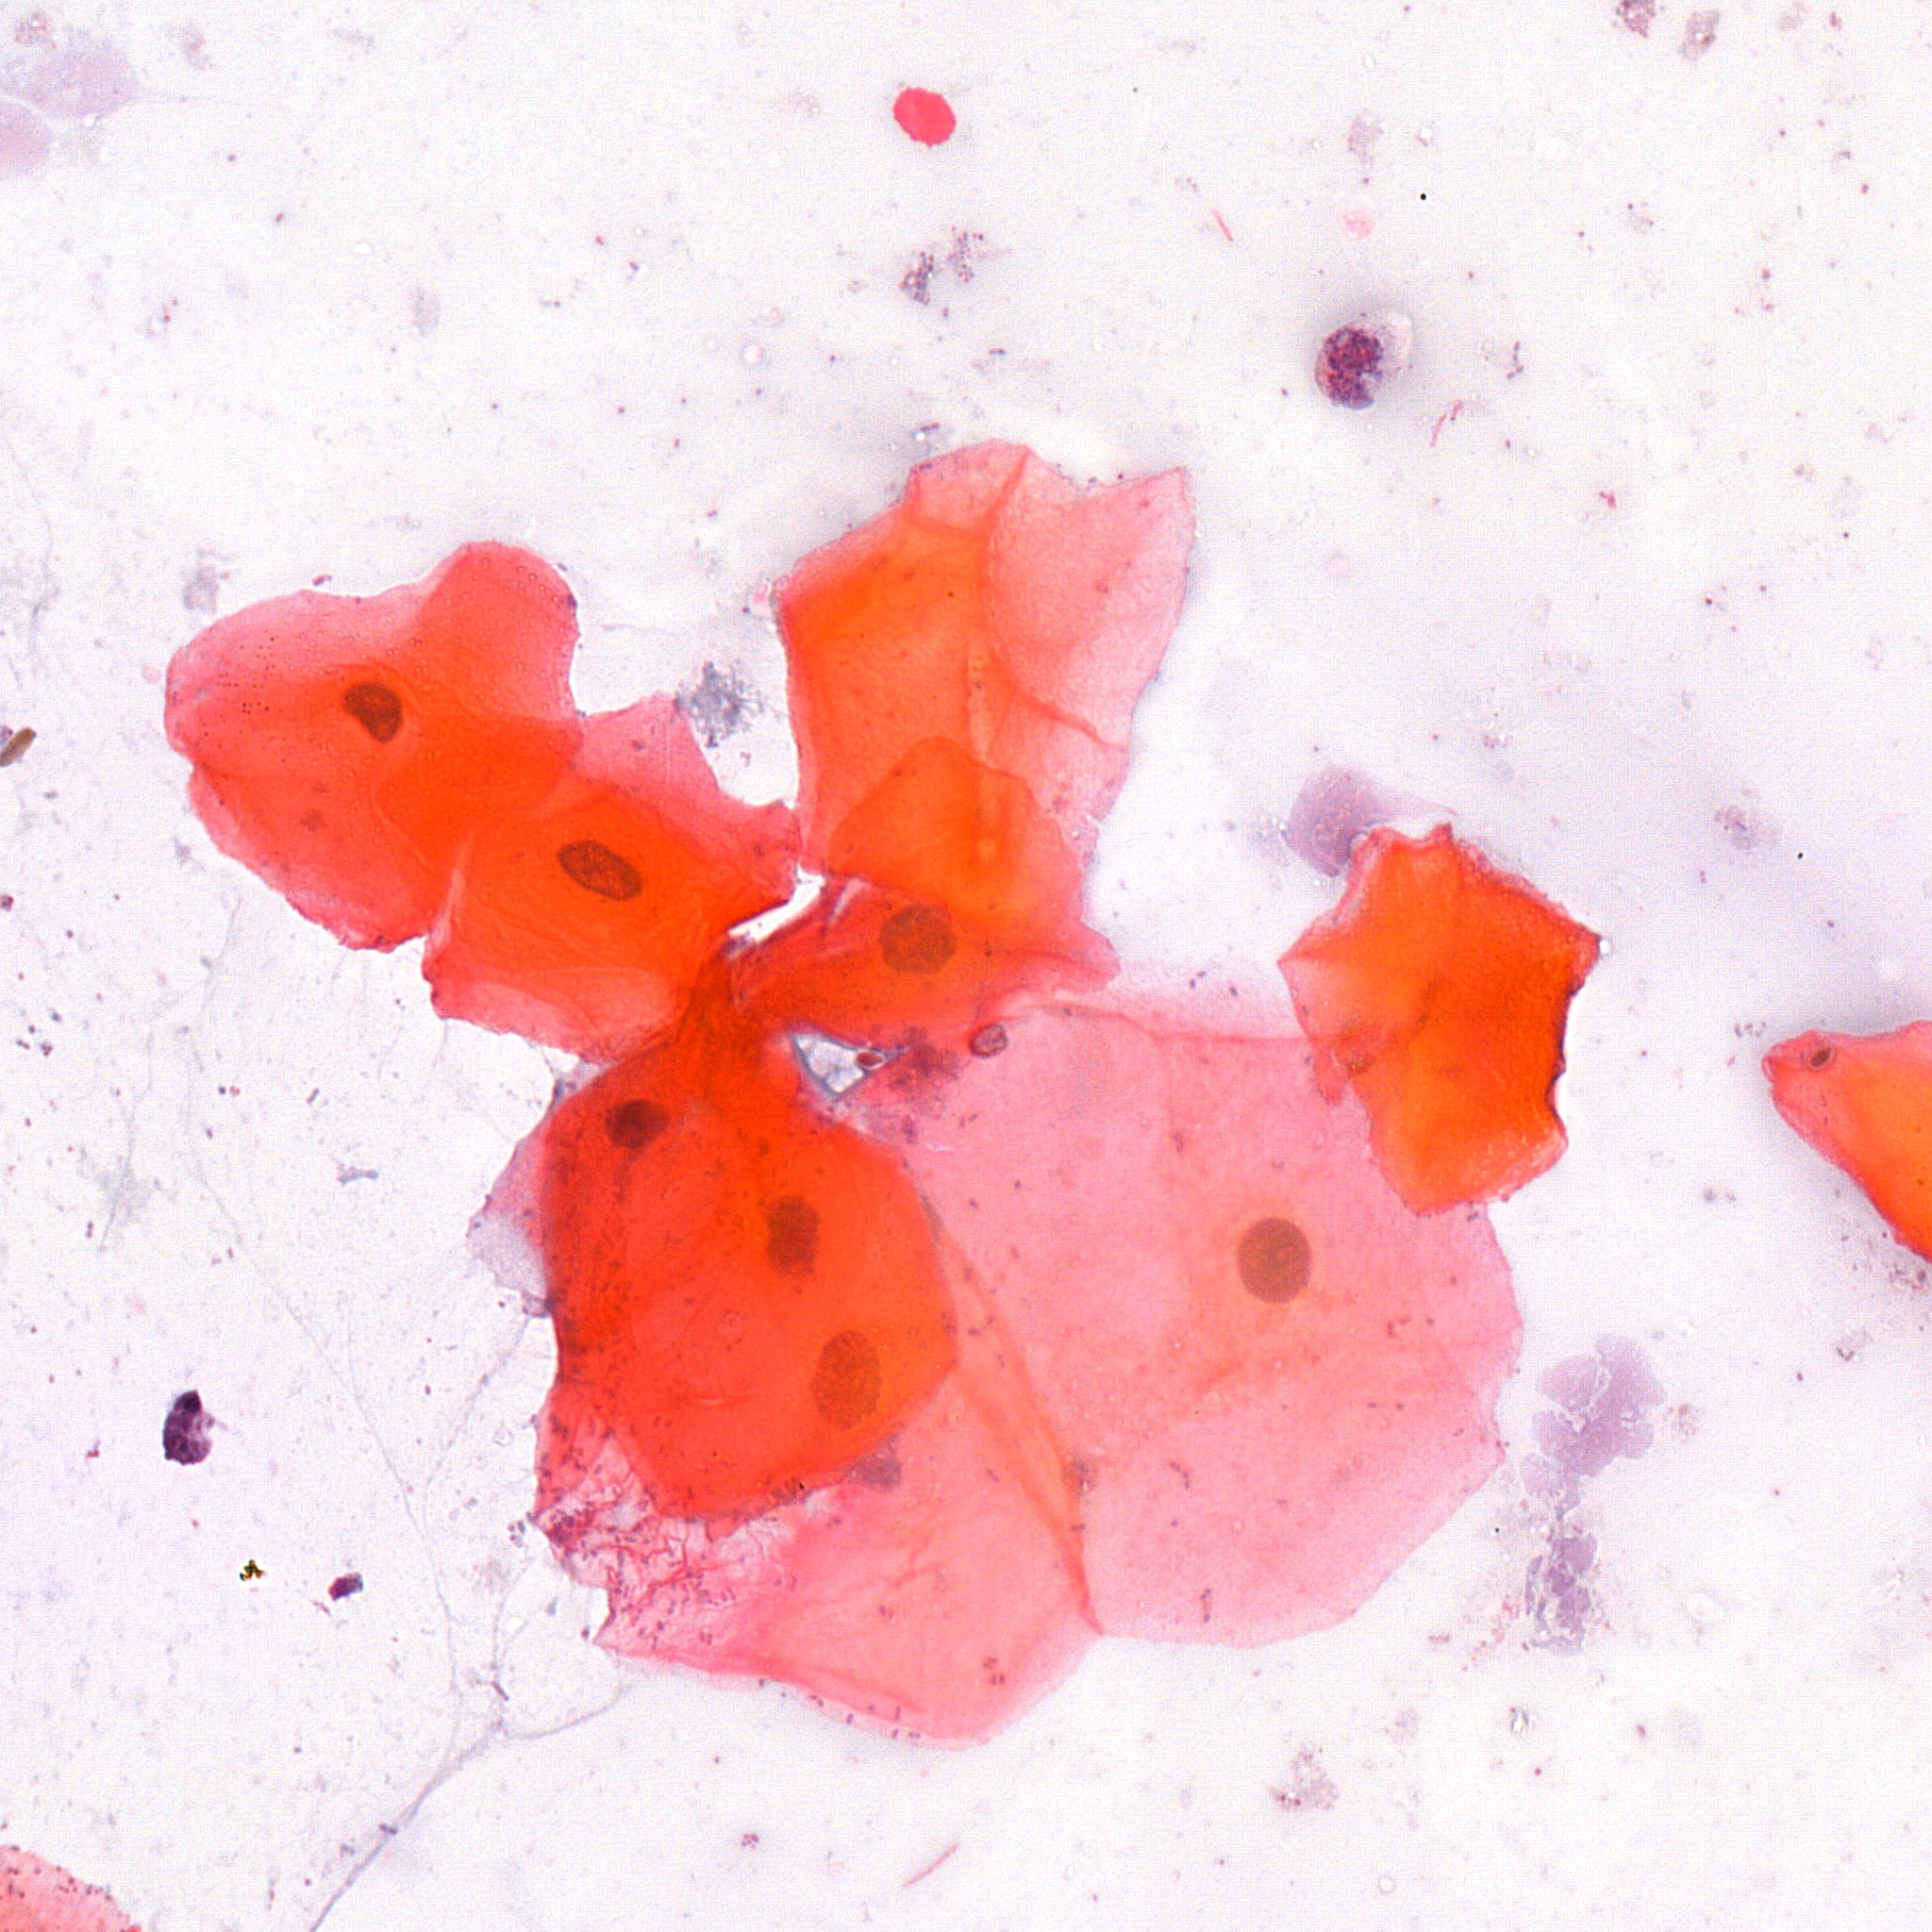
Cells brushed from the oral mucosa, Papanicolaou stain.
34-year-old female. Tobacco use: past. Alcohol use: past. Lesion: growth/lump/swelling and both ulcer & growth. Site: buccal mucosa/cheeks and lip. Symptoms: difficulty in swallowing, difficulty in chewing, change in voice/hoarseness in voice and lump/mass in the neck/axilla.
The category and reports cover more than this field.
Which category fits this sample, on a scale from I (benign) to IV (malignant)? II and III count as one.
Category I: benign squamous cells without atypia.
Patient's initial cytology report: Normal.
Review of this slide: Normal, not good stain.
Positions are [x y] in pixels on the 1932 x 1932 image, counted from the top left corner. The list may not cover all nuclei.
Nuclei: [372 712]; [600 870]; [917 939]; [637 1124]; [794 1236]; [1274 1260]; [845 1379]